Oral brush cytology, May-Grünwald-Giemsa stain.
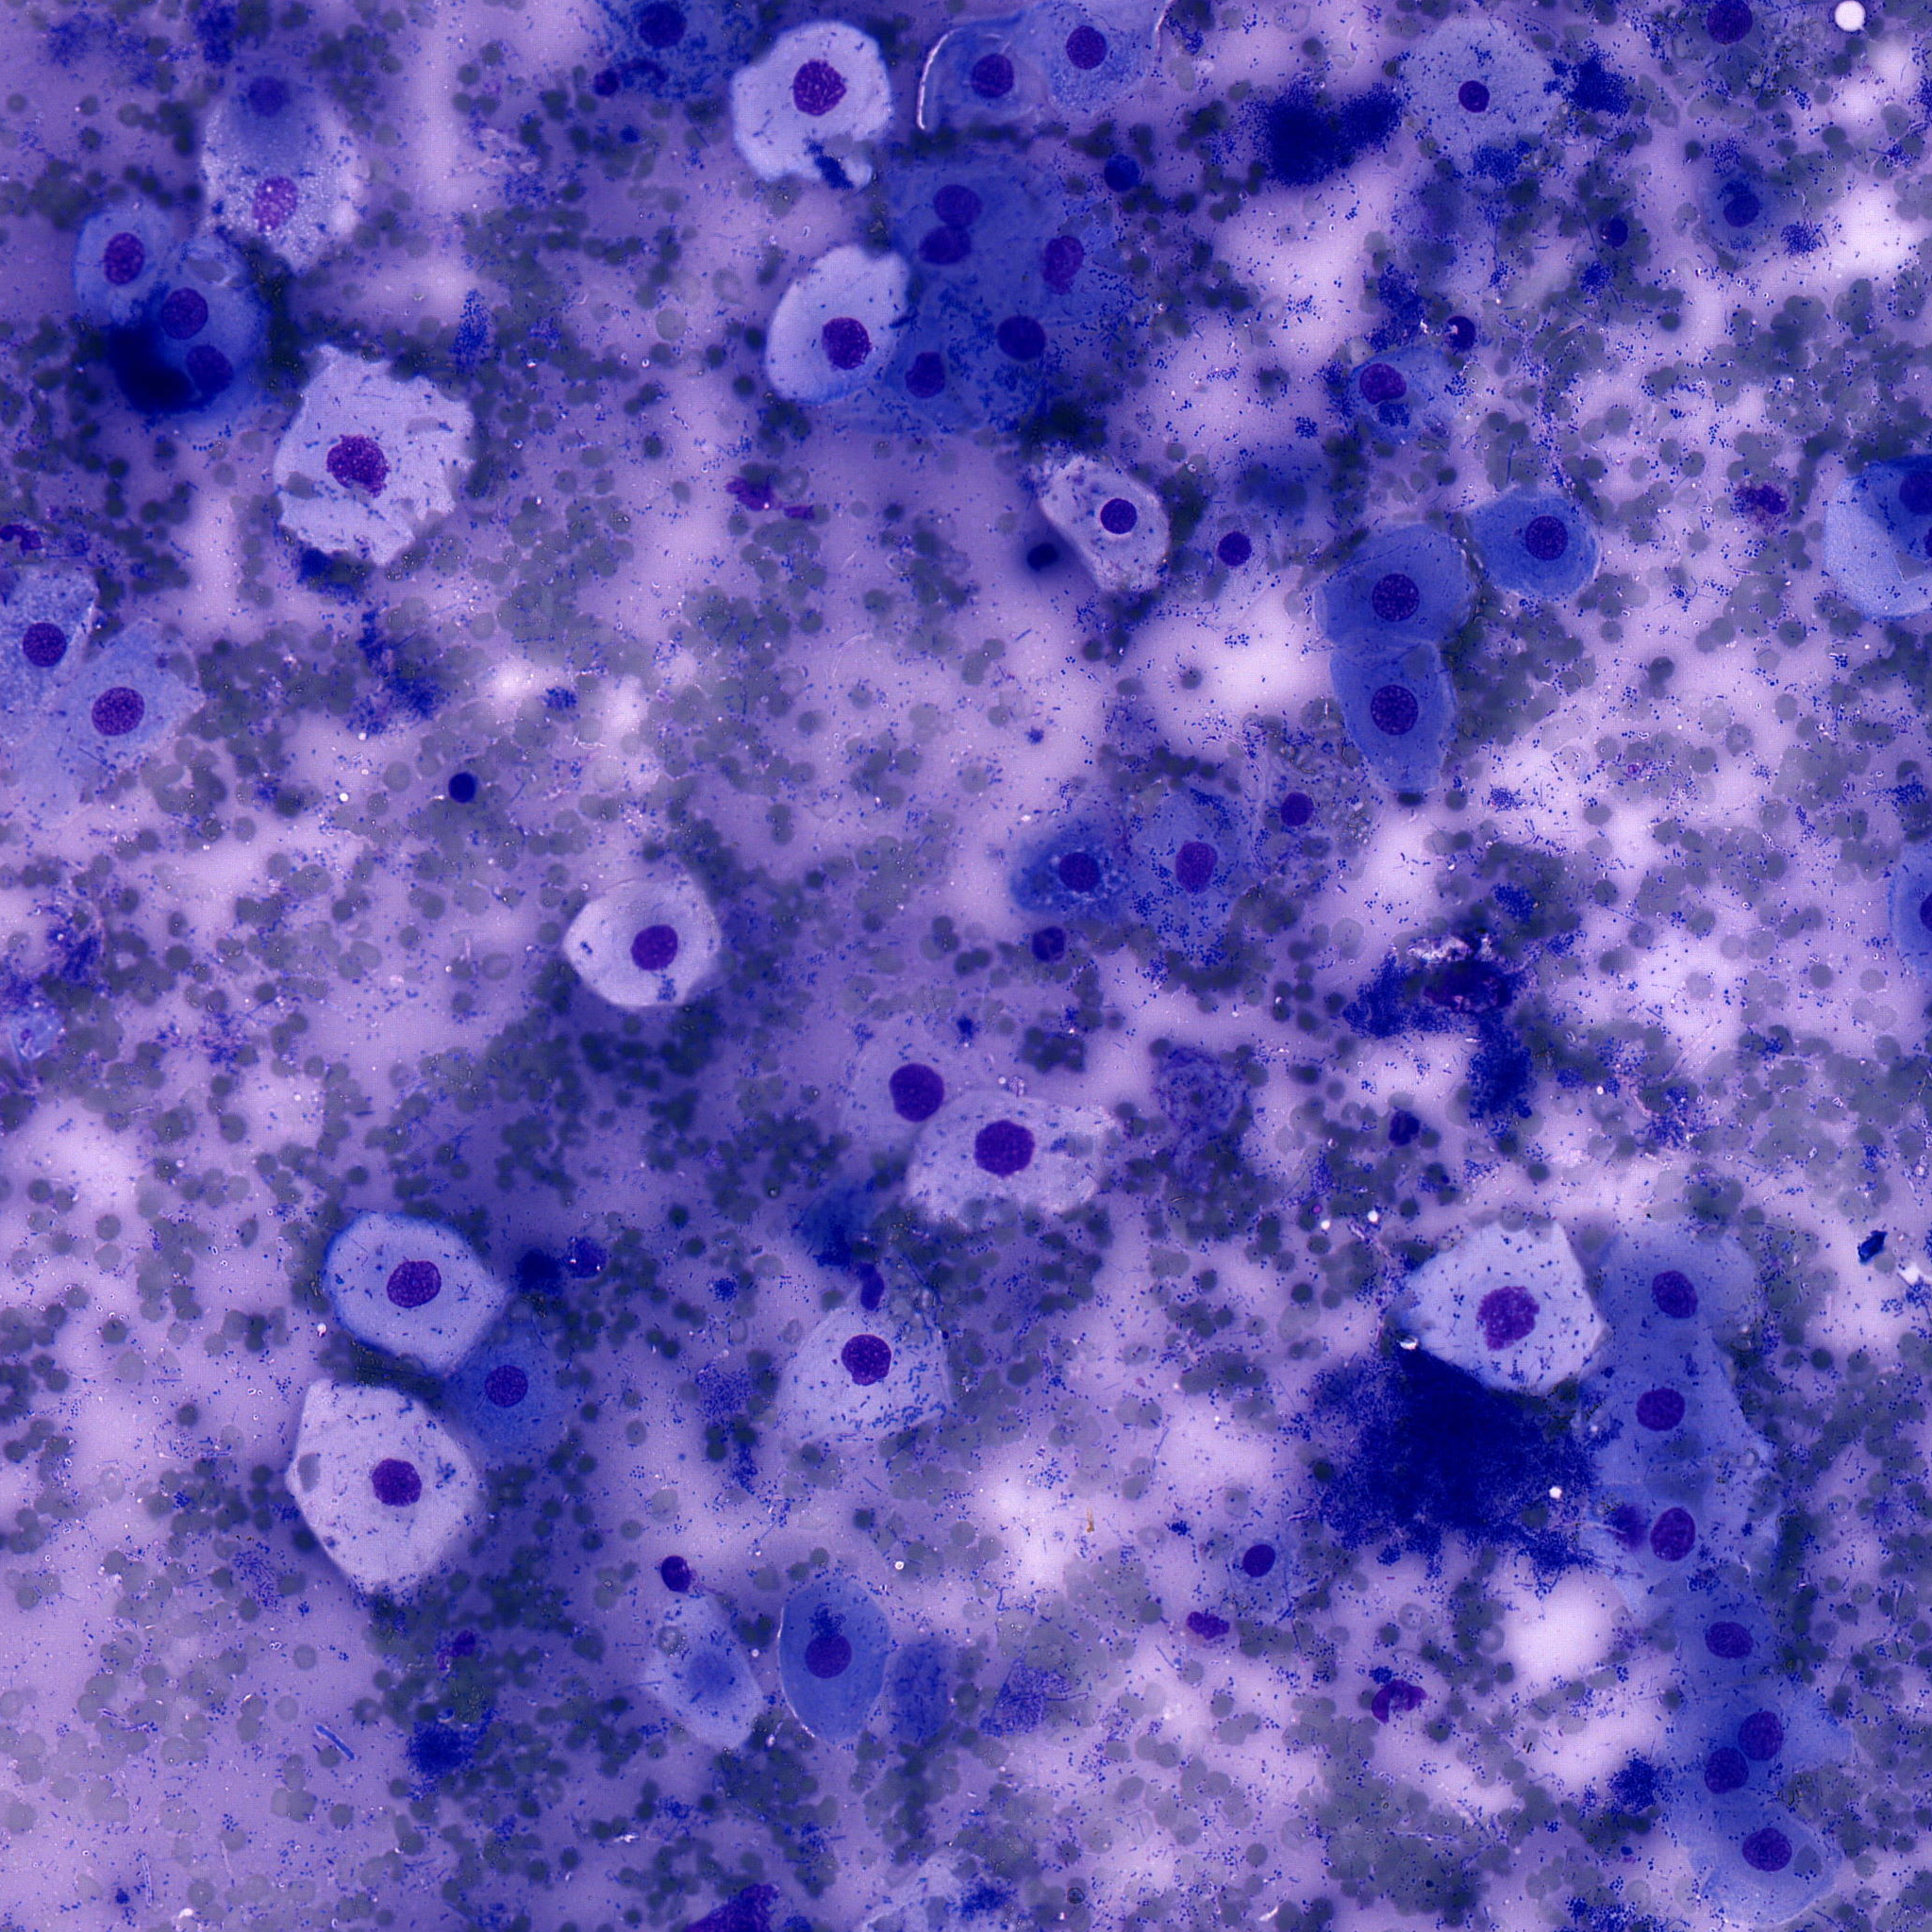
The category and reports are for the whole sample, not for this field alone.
Sample category I (scale I to IV): benign squamous cells without atypia.
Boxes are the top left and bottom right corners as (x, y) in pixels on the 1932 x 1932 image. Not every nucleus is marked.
Nuclei: (636, 6), (687, 48); (1064, 25), (1106, 69); (969, 52), (1013, 99); (791, 58), (844, 115); (1457, 79), (1489, 112); (245, 75), (287, 117); (931, 184), (983, 226); (921, 228), (972, 265); (101, 230), (144, 284); (1041, 235), (1084, 291); (163, 289), (209, 337); (995, 316), (1045, 360); (821, 316), (870, 369); (184, 342), (232, 394); (905, 350), (944, 397); (1360, 365), (1406, 403); (325, 435), (388, 495); (1900, 470), (1932, 516); (1101, 499), (1138, 533); (1524, 515), (1567, 560); (1371, 572), (1419, 621); (21, 621), (67, 667); (1369, 684), (1418, 735); (90, 686), (143, 735); (1174, 841), (1216, 892); (1056, 852), (1101, 891); (630, 924), (678, 971); (889, 1063), (943, 1120); (974, 1120), (1034, 1175); (385, 1259), (440, 1307); (1650, 1270), (1697, 1318); (1477, 1286), (1537, 1349); (840, 1333), (891, 1384); (483, 1363), (527, 1407); (1635, 1387), (1684, 1430); (370, 1457), (421, 1506); (1648, 1506), (1694, 1560); (1705, 1621), (1754, 1657); (807, 1636), (850, 1676); (1737, 1710), (1783, 1758); (1703, 1746), (1748, 1792); (1740, 1825), (1791, 1871)
Original report on the patient: Normal.
Later read of this slide: NILM (glandular cells).